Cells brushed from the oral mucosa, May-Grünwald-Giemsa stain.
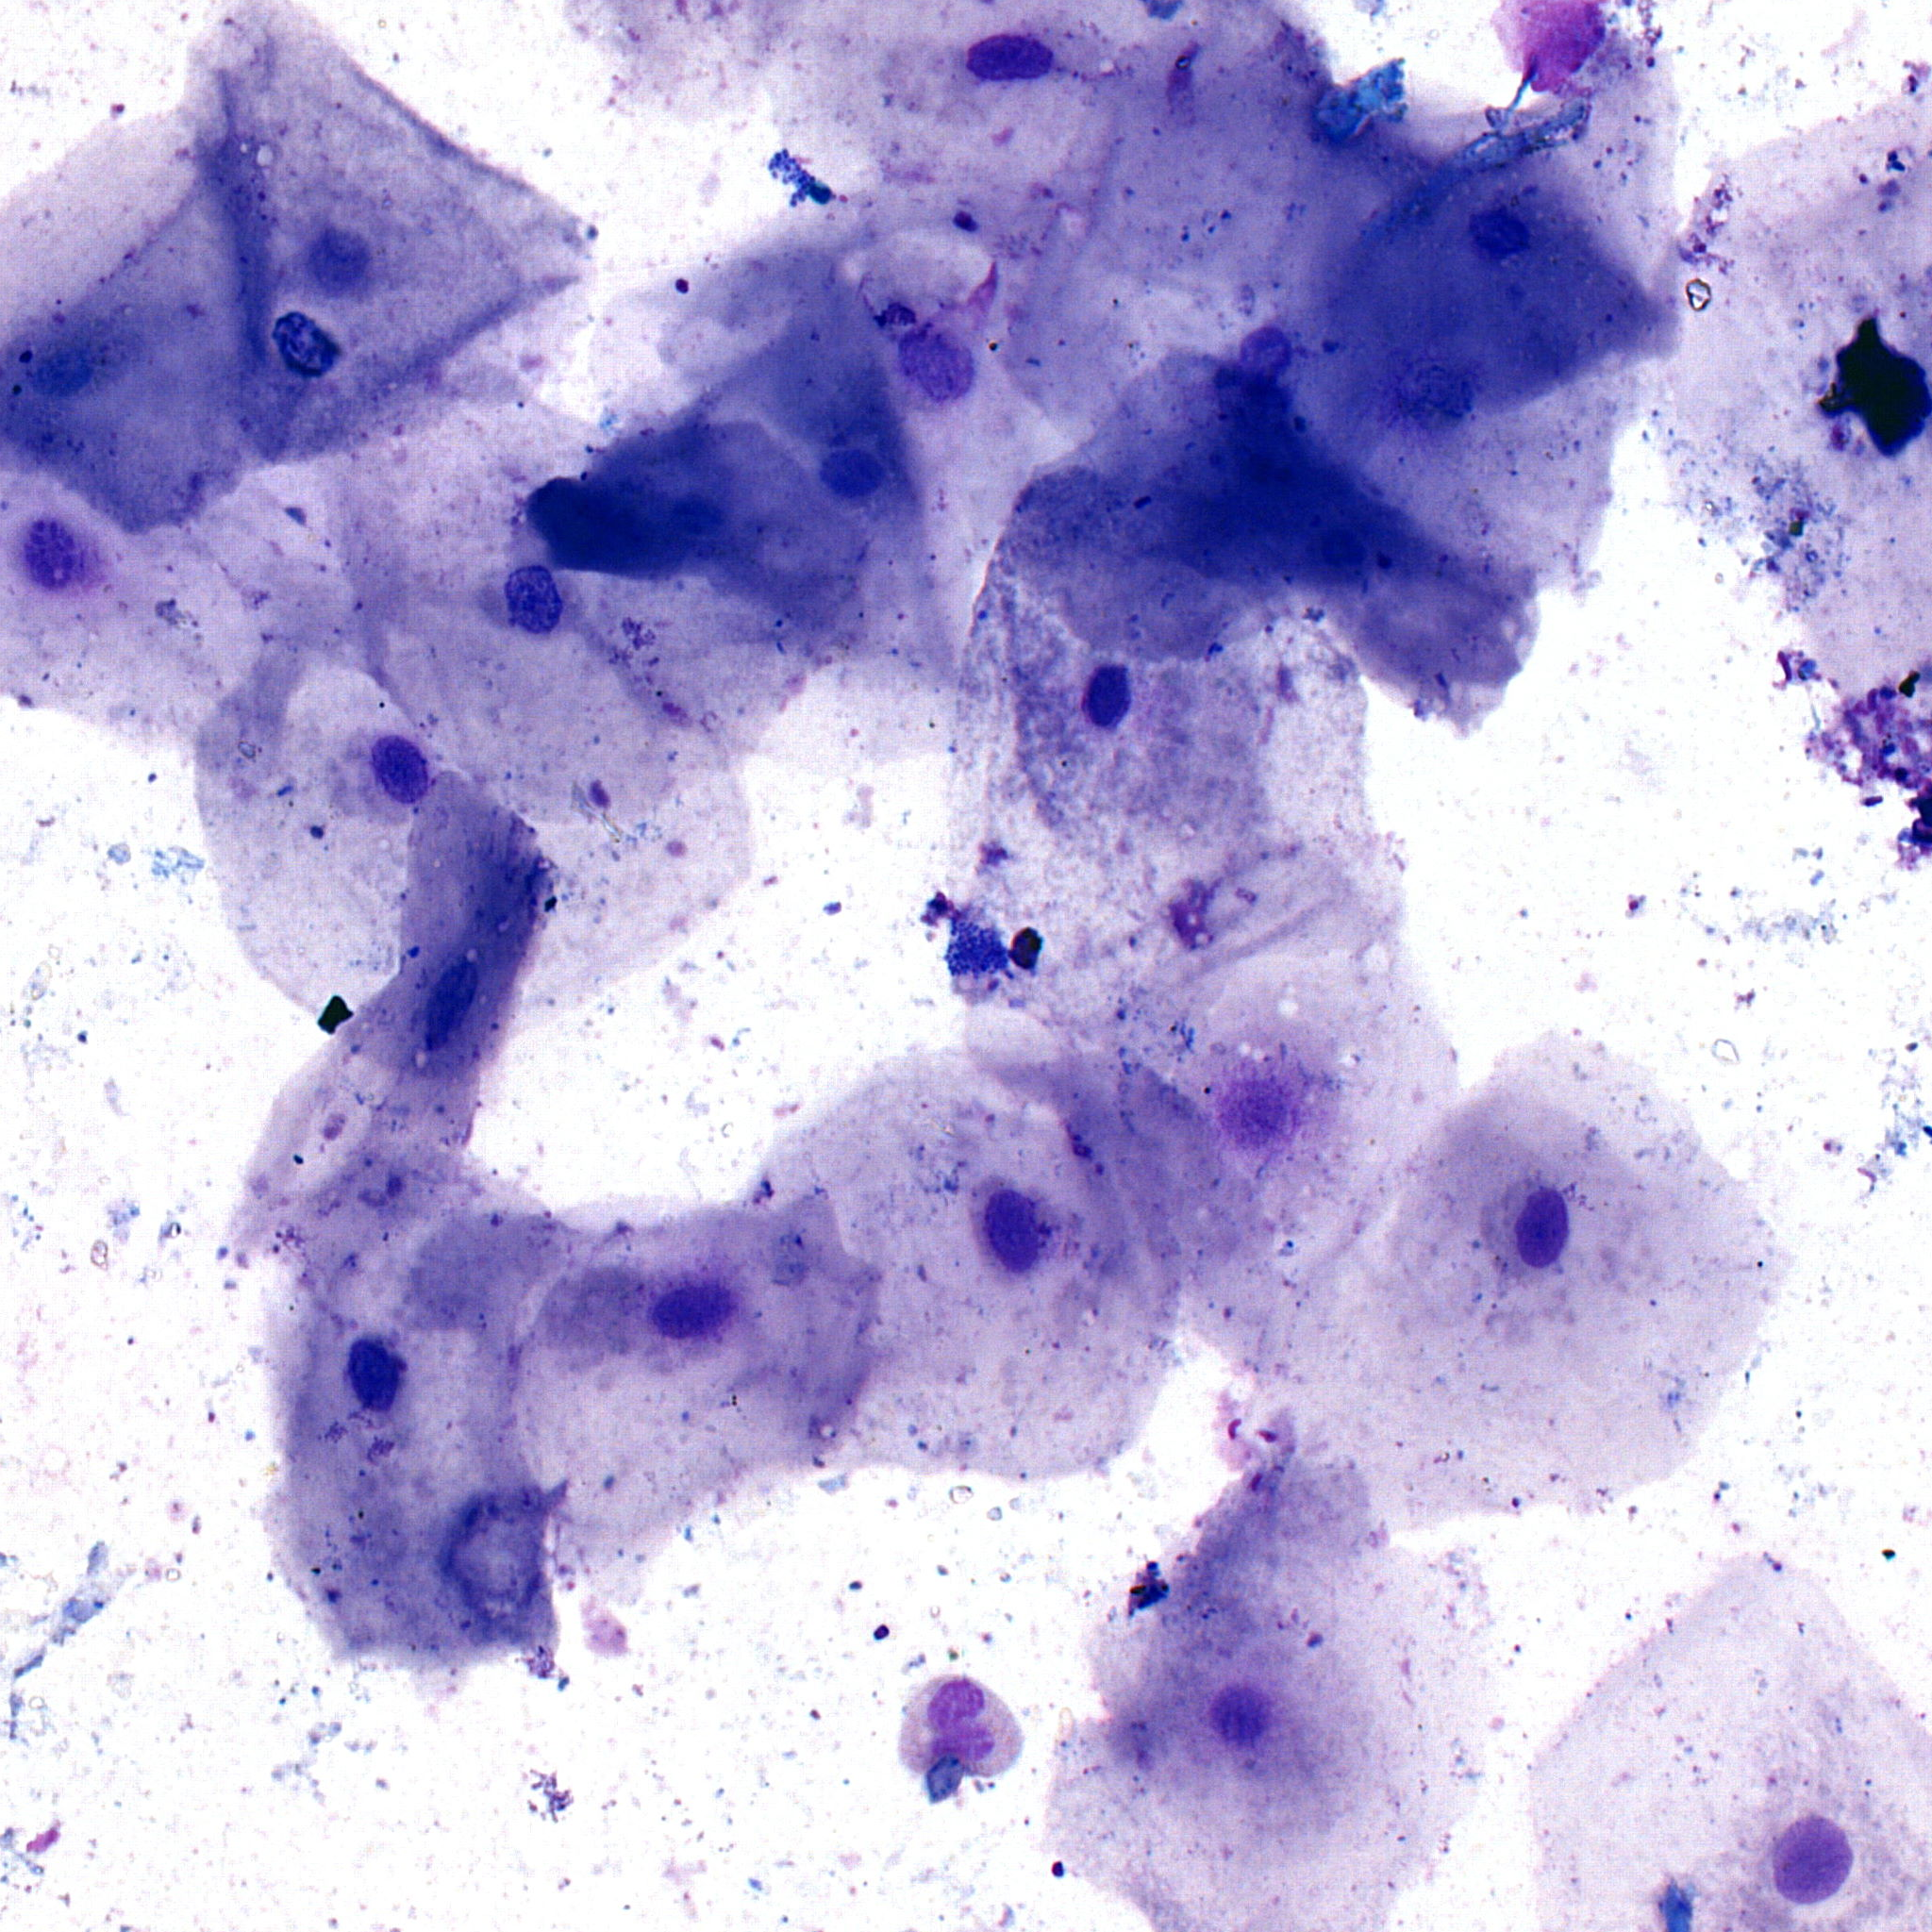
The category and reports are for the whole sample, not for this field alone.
Sample category I (scale I to IV): benign squamous cells without atypia.
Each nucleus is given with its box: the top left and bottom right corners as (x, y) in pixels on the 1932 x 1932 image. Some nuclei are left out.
Nuclei: (966, 33), (1054, 81); (1471, 214), (1531, 261); (305, 228), (366, 297); (1241, 325), (1292, 375); (902, 326), (973, 401); (27, 347), (94, 398); (824, 452), (882, 494); (27, 520), (76, 586); (505, 566), (564, 629); (1079, 662), (1132, 729); (369, 736), (425, 802); (426, 964), (478, 1051); (1223, 1077), (1287, 1154); (1513, 1186), (1569, 1268); (986, 1189), (1037, 1273); (651, 1287), (730, 1339); (348, 1340), (398, 1413); (1209, 1683), (1265, 1744); (1774, 1816), (1853, 1907)
Original report on the patient: Normal.
Later read of this slide: NILM.